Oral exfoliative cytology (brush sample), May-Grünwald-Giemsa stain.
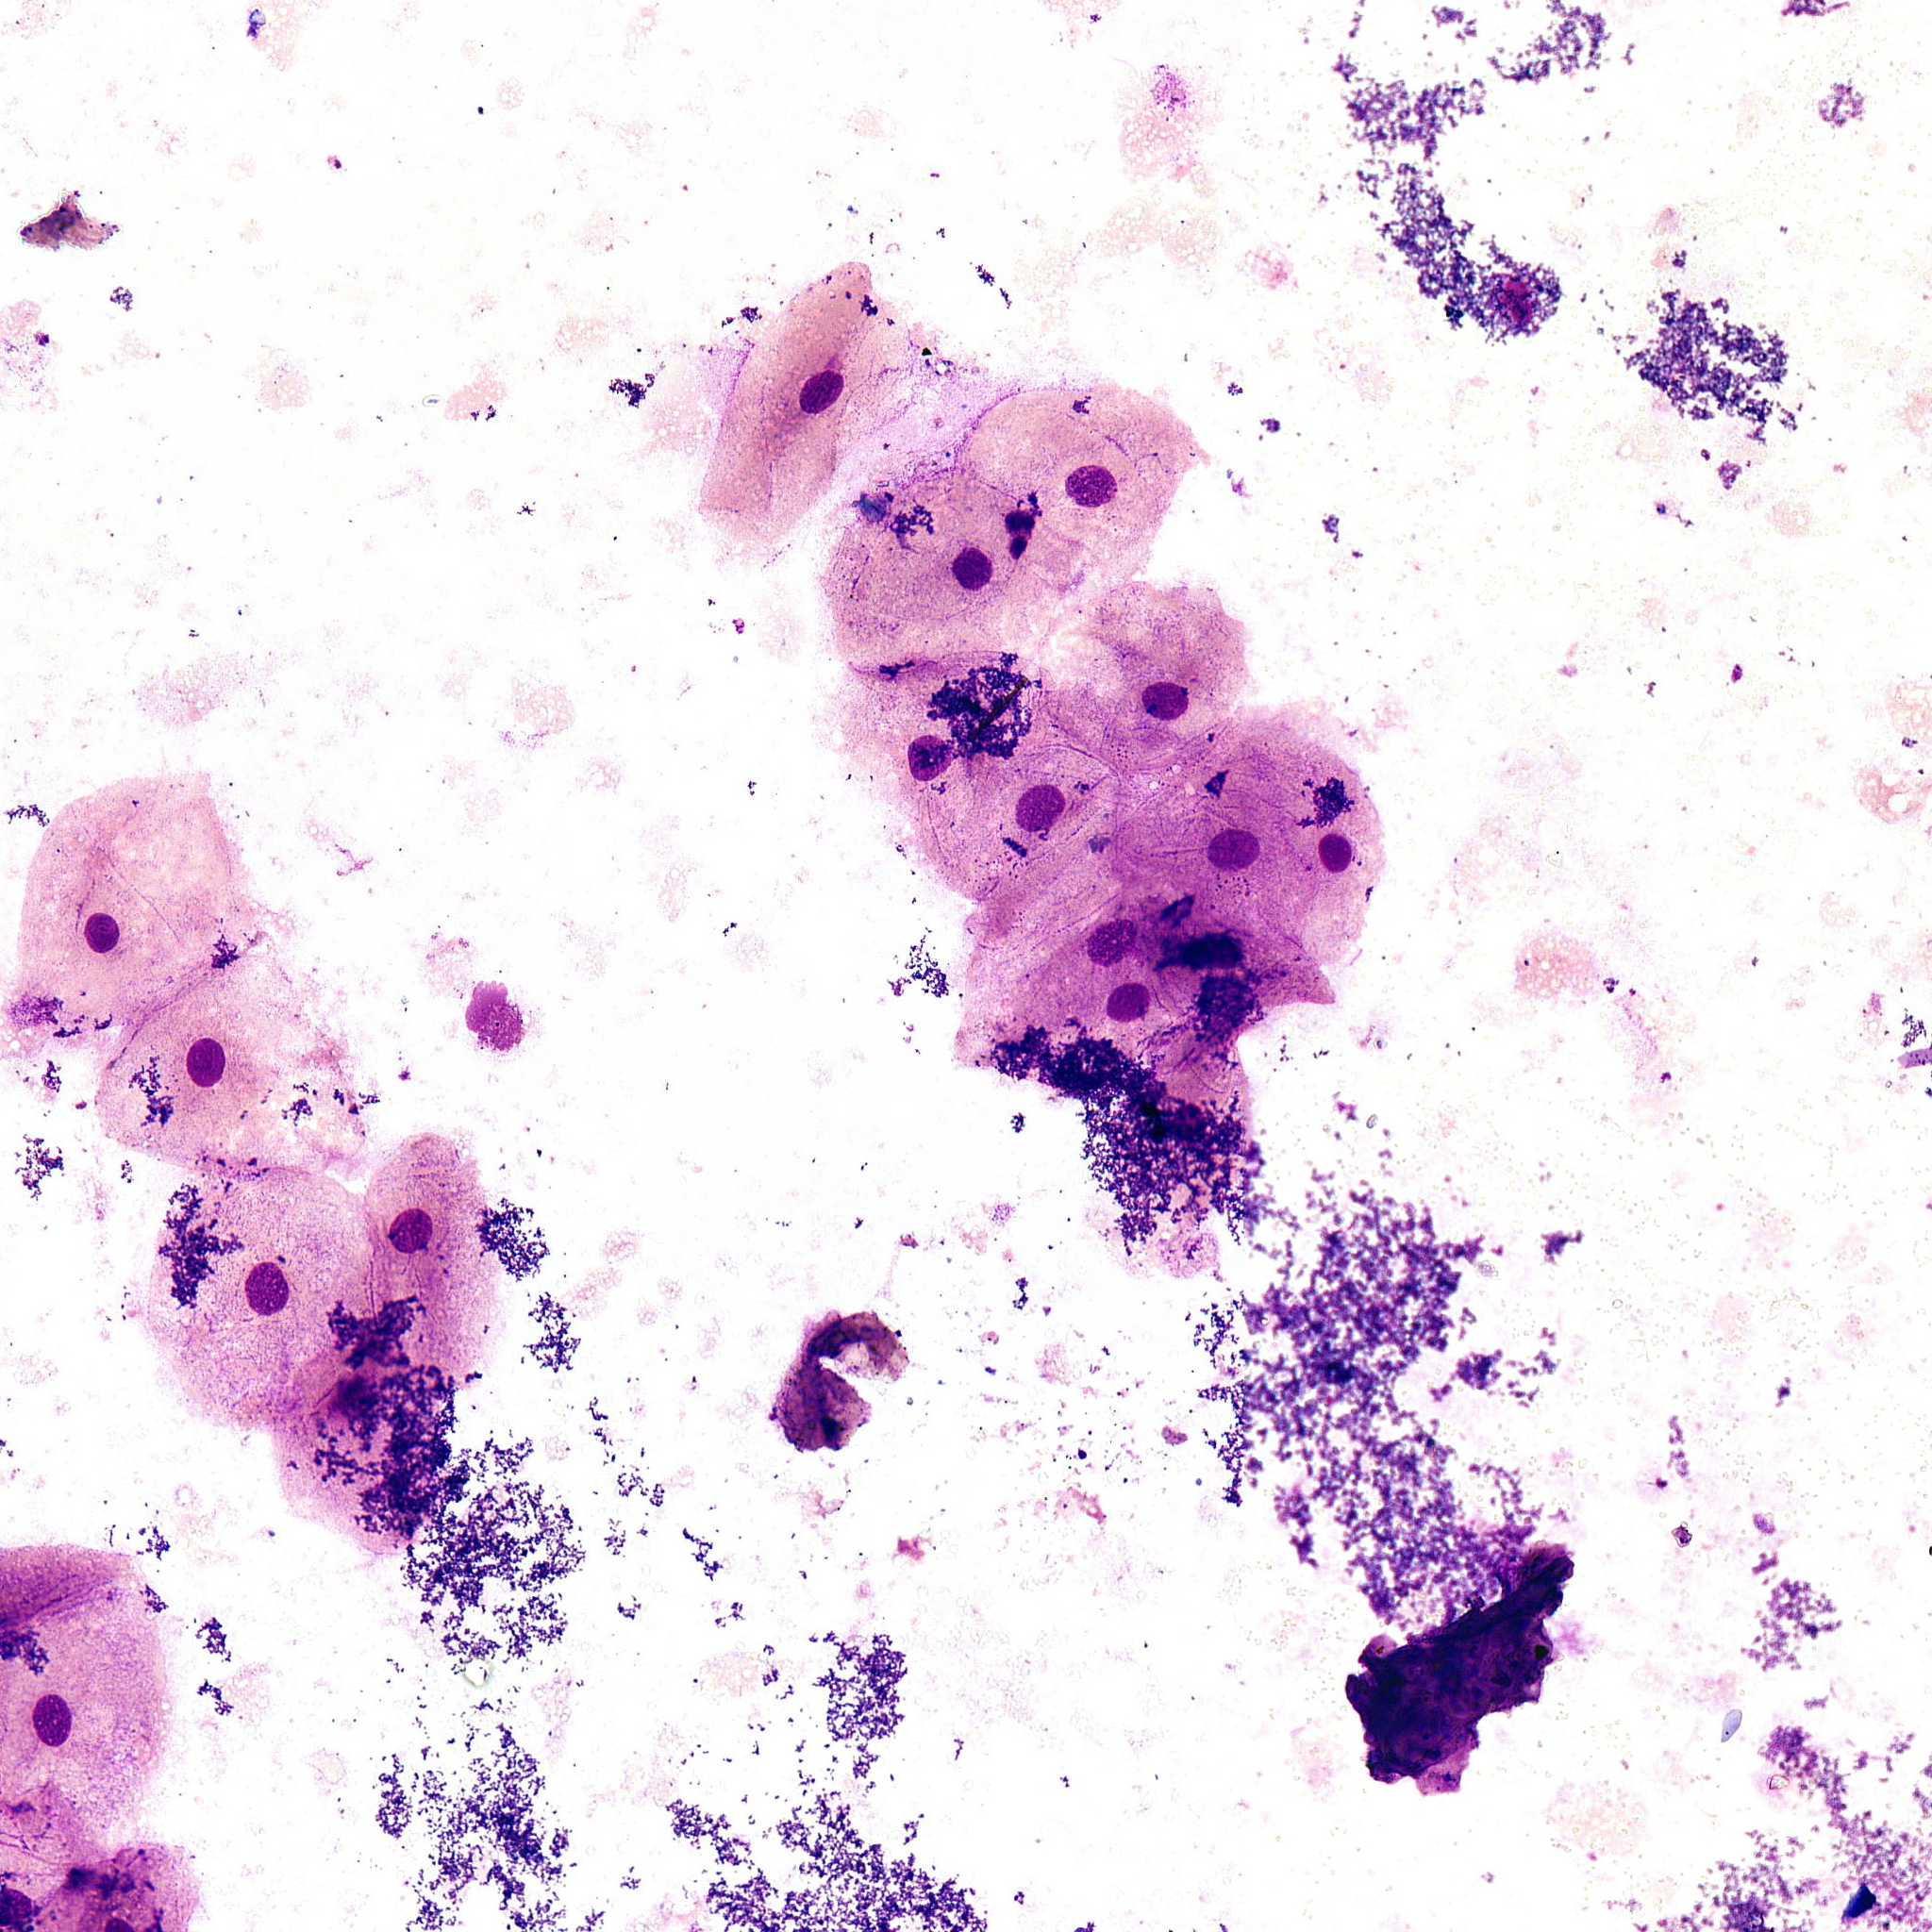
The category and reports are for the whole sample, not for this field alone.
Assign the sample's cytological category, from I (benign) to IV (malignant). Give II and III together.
Category I: normal or benign squamous epithelial cells, no cytological atypia.
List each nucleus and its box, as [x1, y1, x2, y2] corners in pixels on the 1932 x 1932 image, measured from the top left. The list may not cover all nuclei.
Nuclei: [800, 371, 843, 414]; [1066, 465, 1118, 507]; [954, 549, 991, 590]; [1142, 683, 1188, 720]; [907, 736, 951, 781]; [1017, 786, 1065, 833]; [1207, 829, 1259, 873]; [1320, 835, 1350, 870]; [86, 913, 118, 952]; [1086, 919, 1138, 968]; [1108, 983, 1150, 1019]; [188, 1038, 225, 1087]; [387, 1209, 432, 1253]; [246, 1263, 288, 1314]; [34, 1695, 72, 1747]
First report, for the patient: Normal.
Second report, for this slide: NILM.